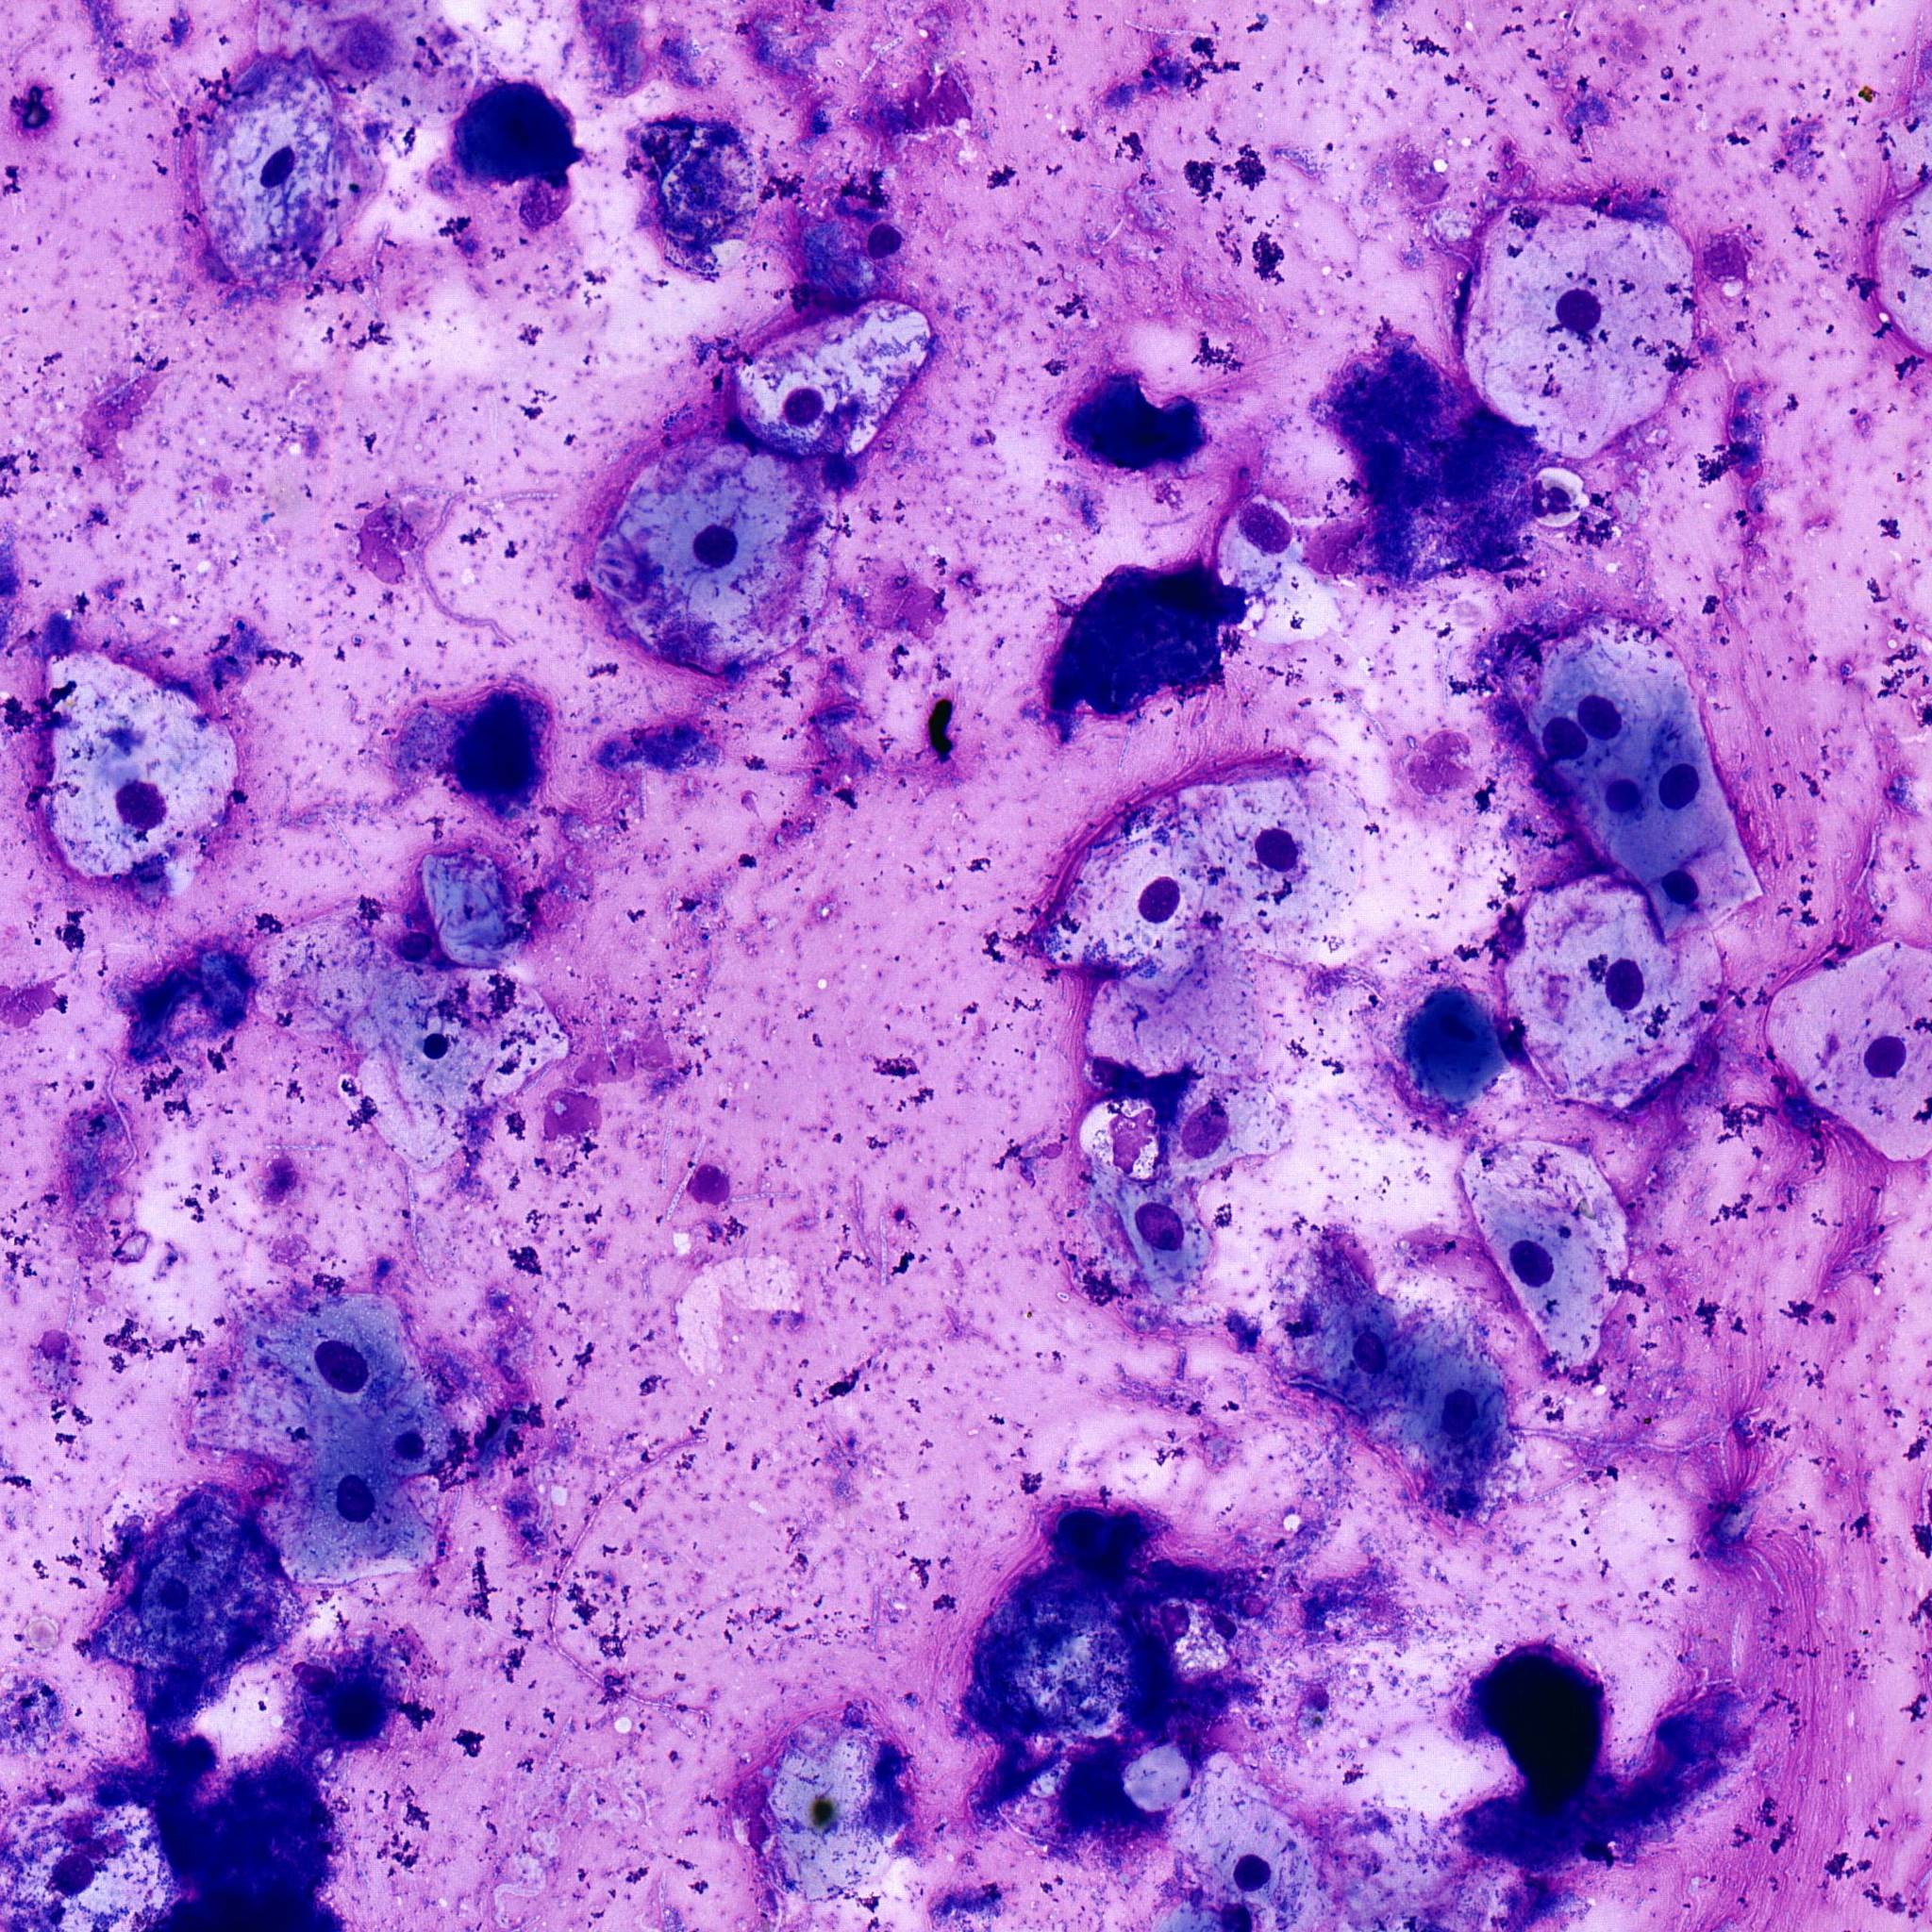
Oral brush cytology, MGG stain.
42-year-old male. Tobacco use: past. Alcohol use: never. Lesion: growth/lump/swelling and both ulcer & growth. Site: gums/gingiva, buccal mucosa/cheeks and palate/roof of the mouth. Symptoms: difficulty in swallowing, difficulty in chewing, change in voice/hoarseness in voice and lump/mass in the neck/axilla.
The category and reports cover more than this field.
Cytological category of the sample: II or III of IV, mild changes up to atypical or suspicious cells, not definitely malignant.
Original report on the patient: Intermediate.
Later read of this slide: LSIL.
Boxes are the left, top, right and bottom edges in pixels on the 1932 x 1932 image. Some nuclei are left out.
Nuclei: left=260, top=147, right=294, bottom=187; left=1556, top=289, right=1600, bottom=333; left=783, top=388, right=824, bottom=425; left=692, top=525, right=737, bottom=571; left=1577, top=695, right=1621, bottom=740; left=1658, top=763, right=1699, bottom=808; left=115, top=780, right=166, bottom=831; left=1254, top=828, right=1297, bottom=871; left=1139, top=876, right=1179, bottom=923; left=1605, top=958, right=1643, bottom=1013; left=423, top=1033, right=448, bottom=1058; left=1864, top=1036, right=1906, bottom=1078; left=1134, top=1202, right=1183, bottom=1250; left=1508, top=1240, right=1553, bottom=1287; left=1354, top=1331, right=1386, bottom=1374; left=315, top=1341, right=366, bottom=1391; left=1441, top=1389, right=1477, bottom=1434; left=393, top=1431, right=425, bottom=1459; left=338, top=1474, right=375, bottom=1521; left=160, top=1579, right=188, bottom=1610; left=335, top=1680, right=390, bottom=1740; left=1233, top=1854, right=1270, bottom=1890; left=54, top=1855, right=96, bottom=1897; left=1221, top=1903, right=1252, bottom=1931